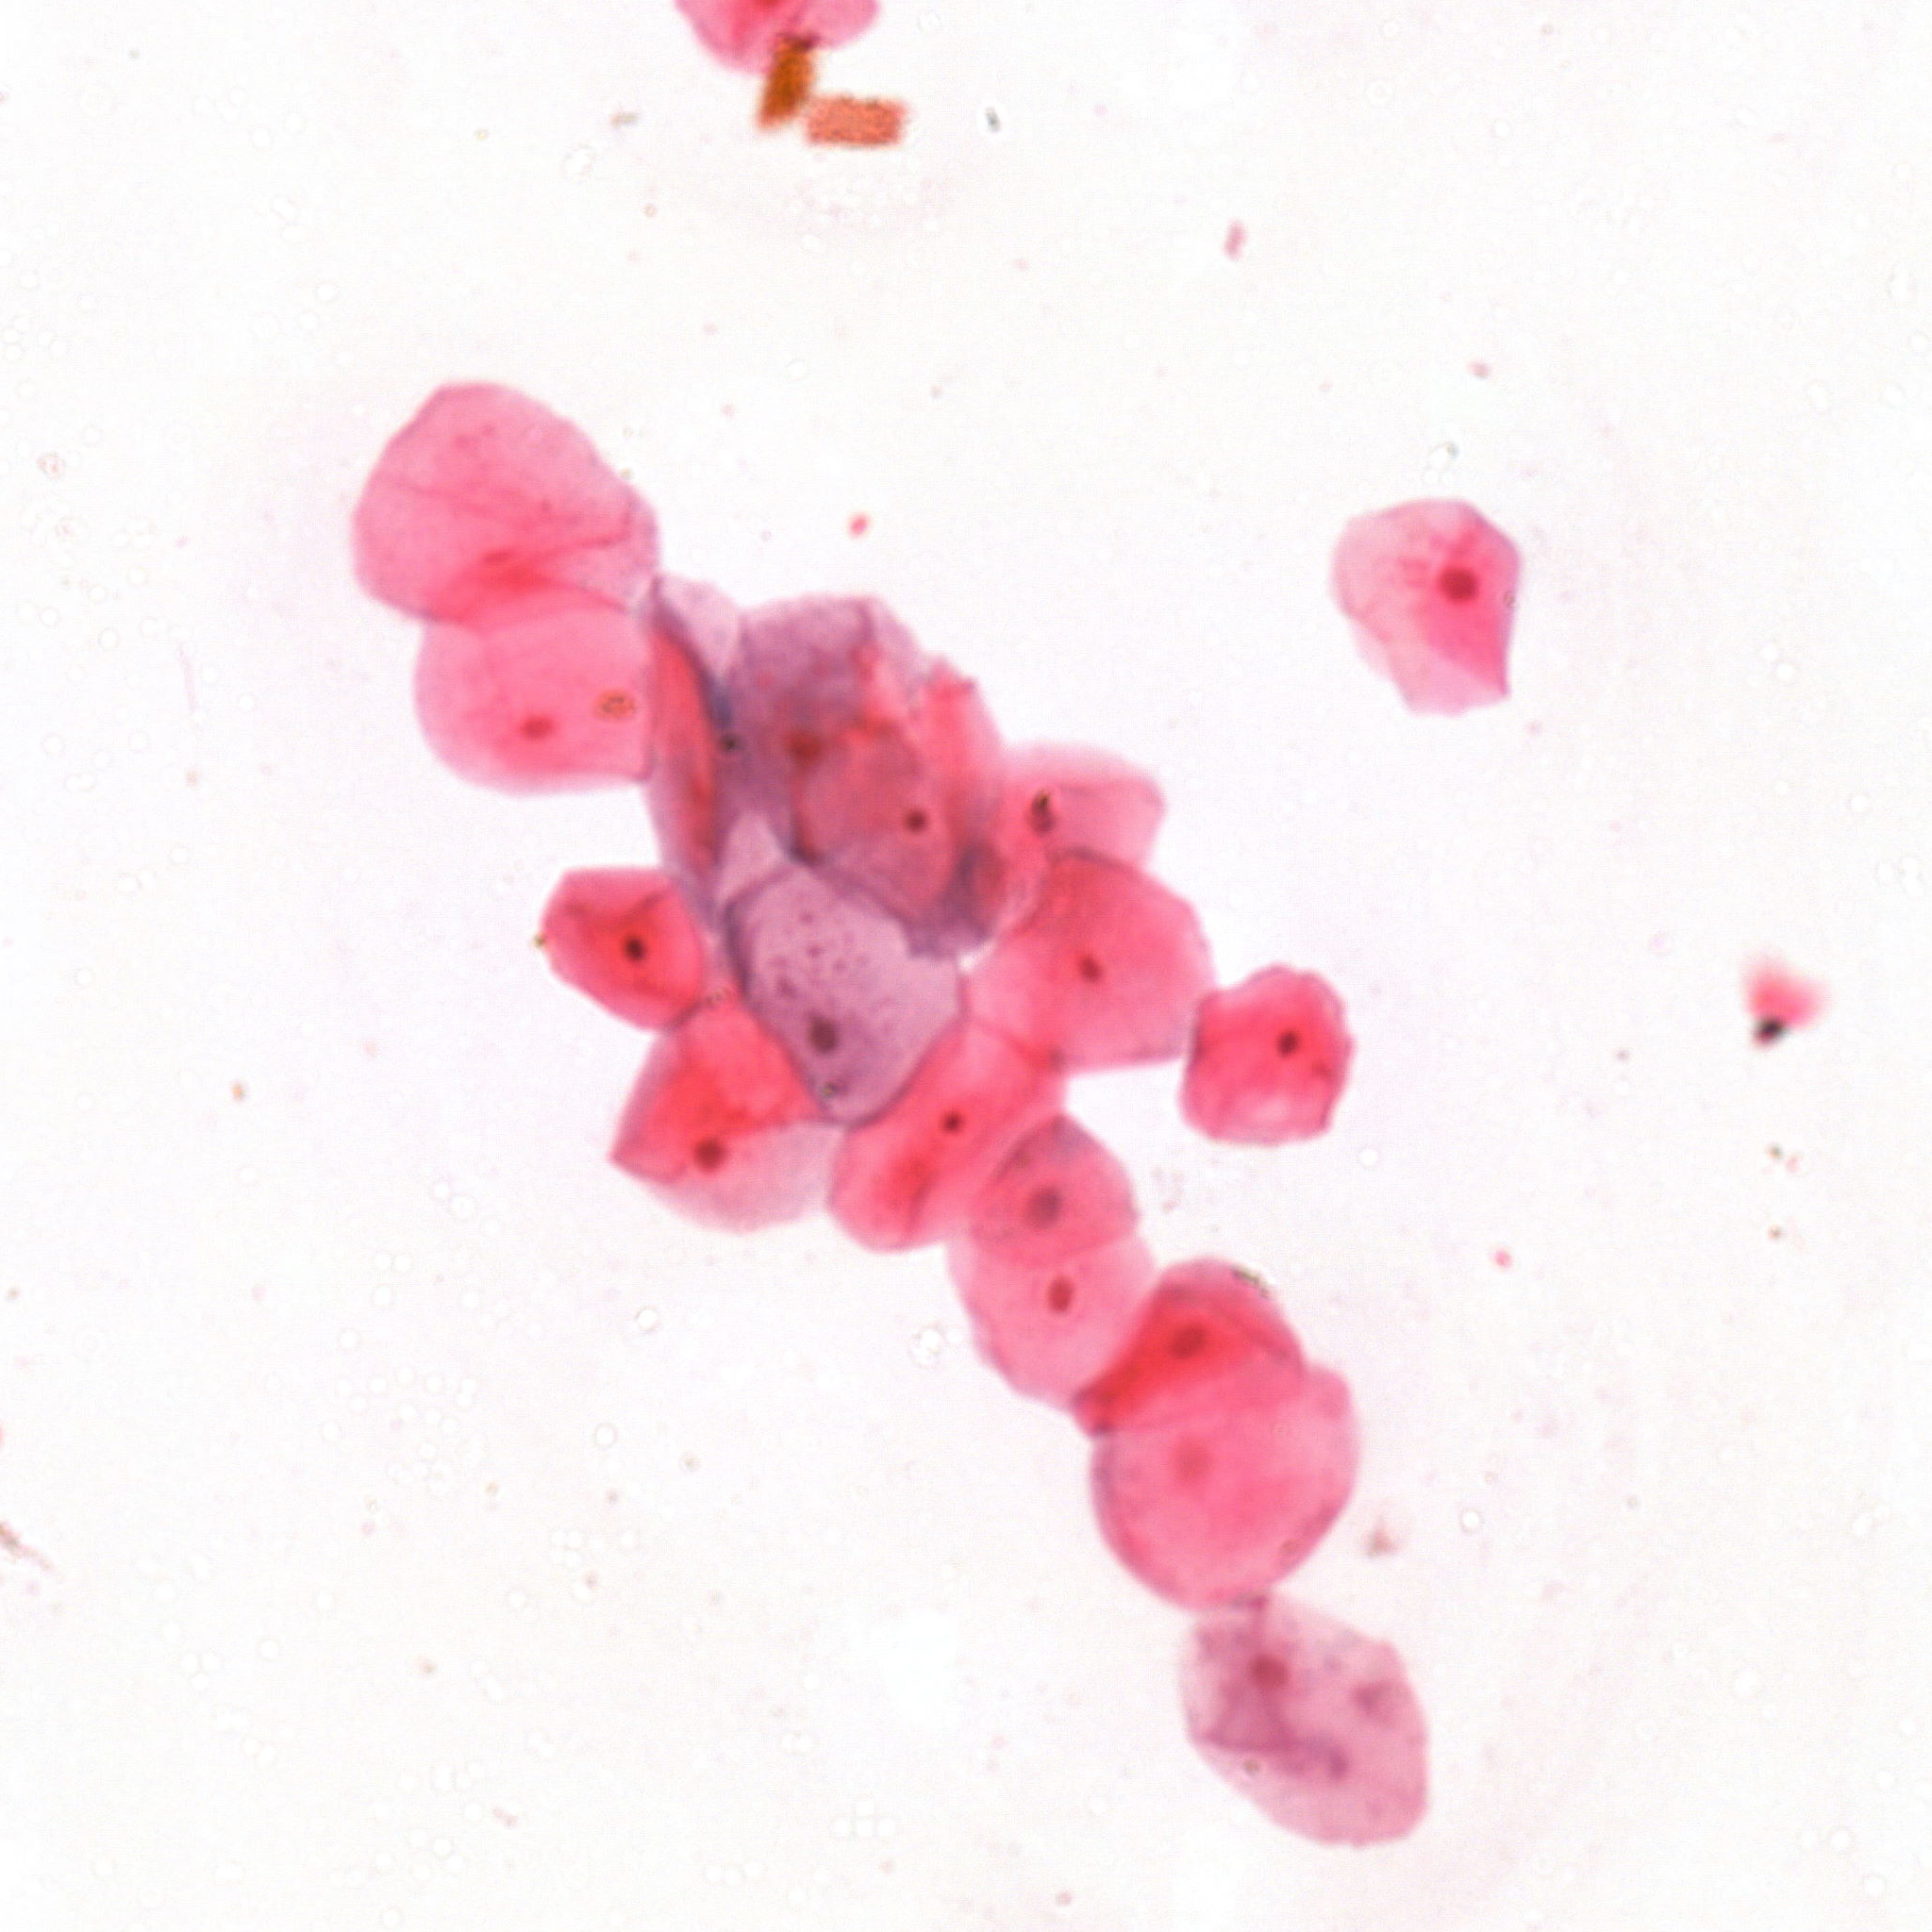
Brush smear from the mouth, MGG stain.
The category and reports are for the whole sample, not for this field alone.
The sample was graded category I on a scale from I to IV: benign squamous cells without atypia.
Patient's initial cytology report: Normal.
Review of this slide: NILM.
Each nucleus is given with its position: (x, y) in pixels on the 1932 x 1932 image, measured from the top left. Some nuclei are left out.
Nuclei: (1460, 584); (538, 729); (803, 748); (1042, 813); (916, 821); (636, 949); (1089, 968); (824, 1037); (1288, 1045); (953, 1123); (709, 1157); (1044, 1209); (1061, 1296); (1187, 1343); (1266, 1674)